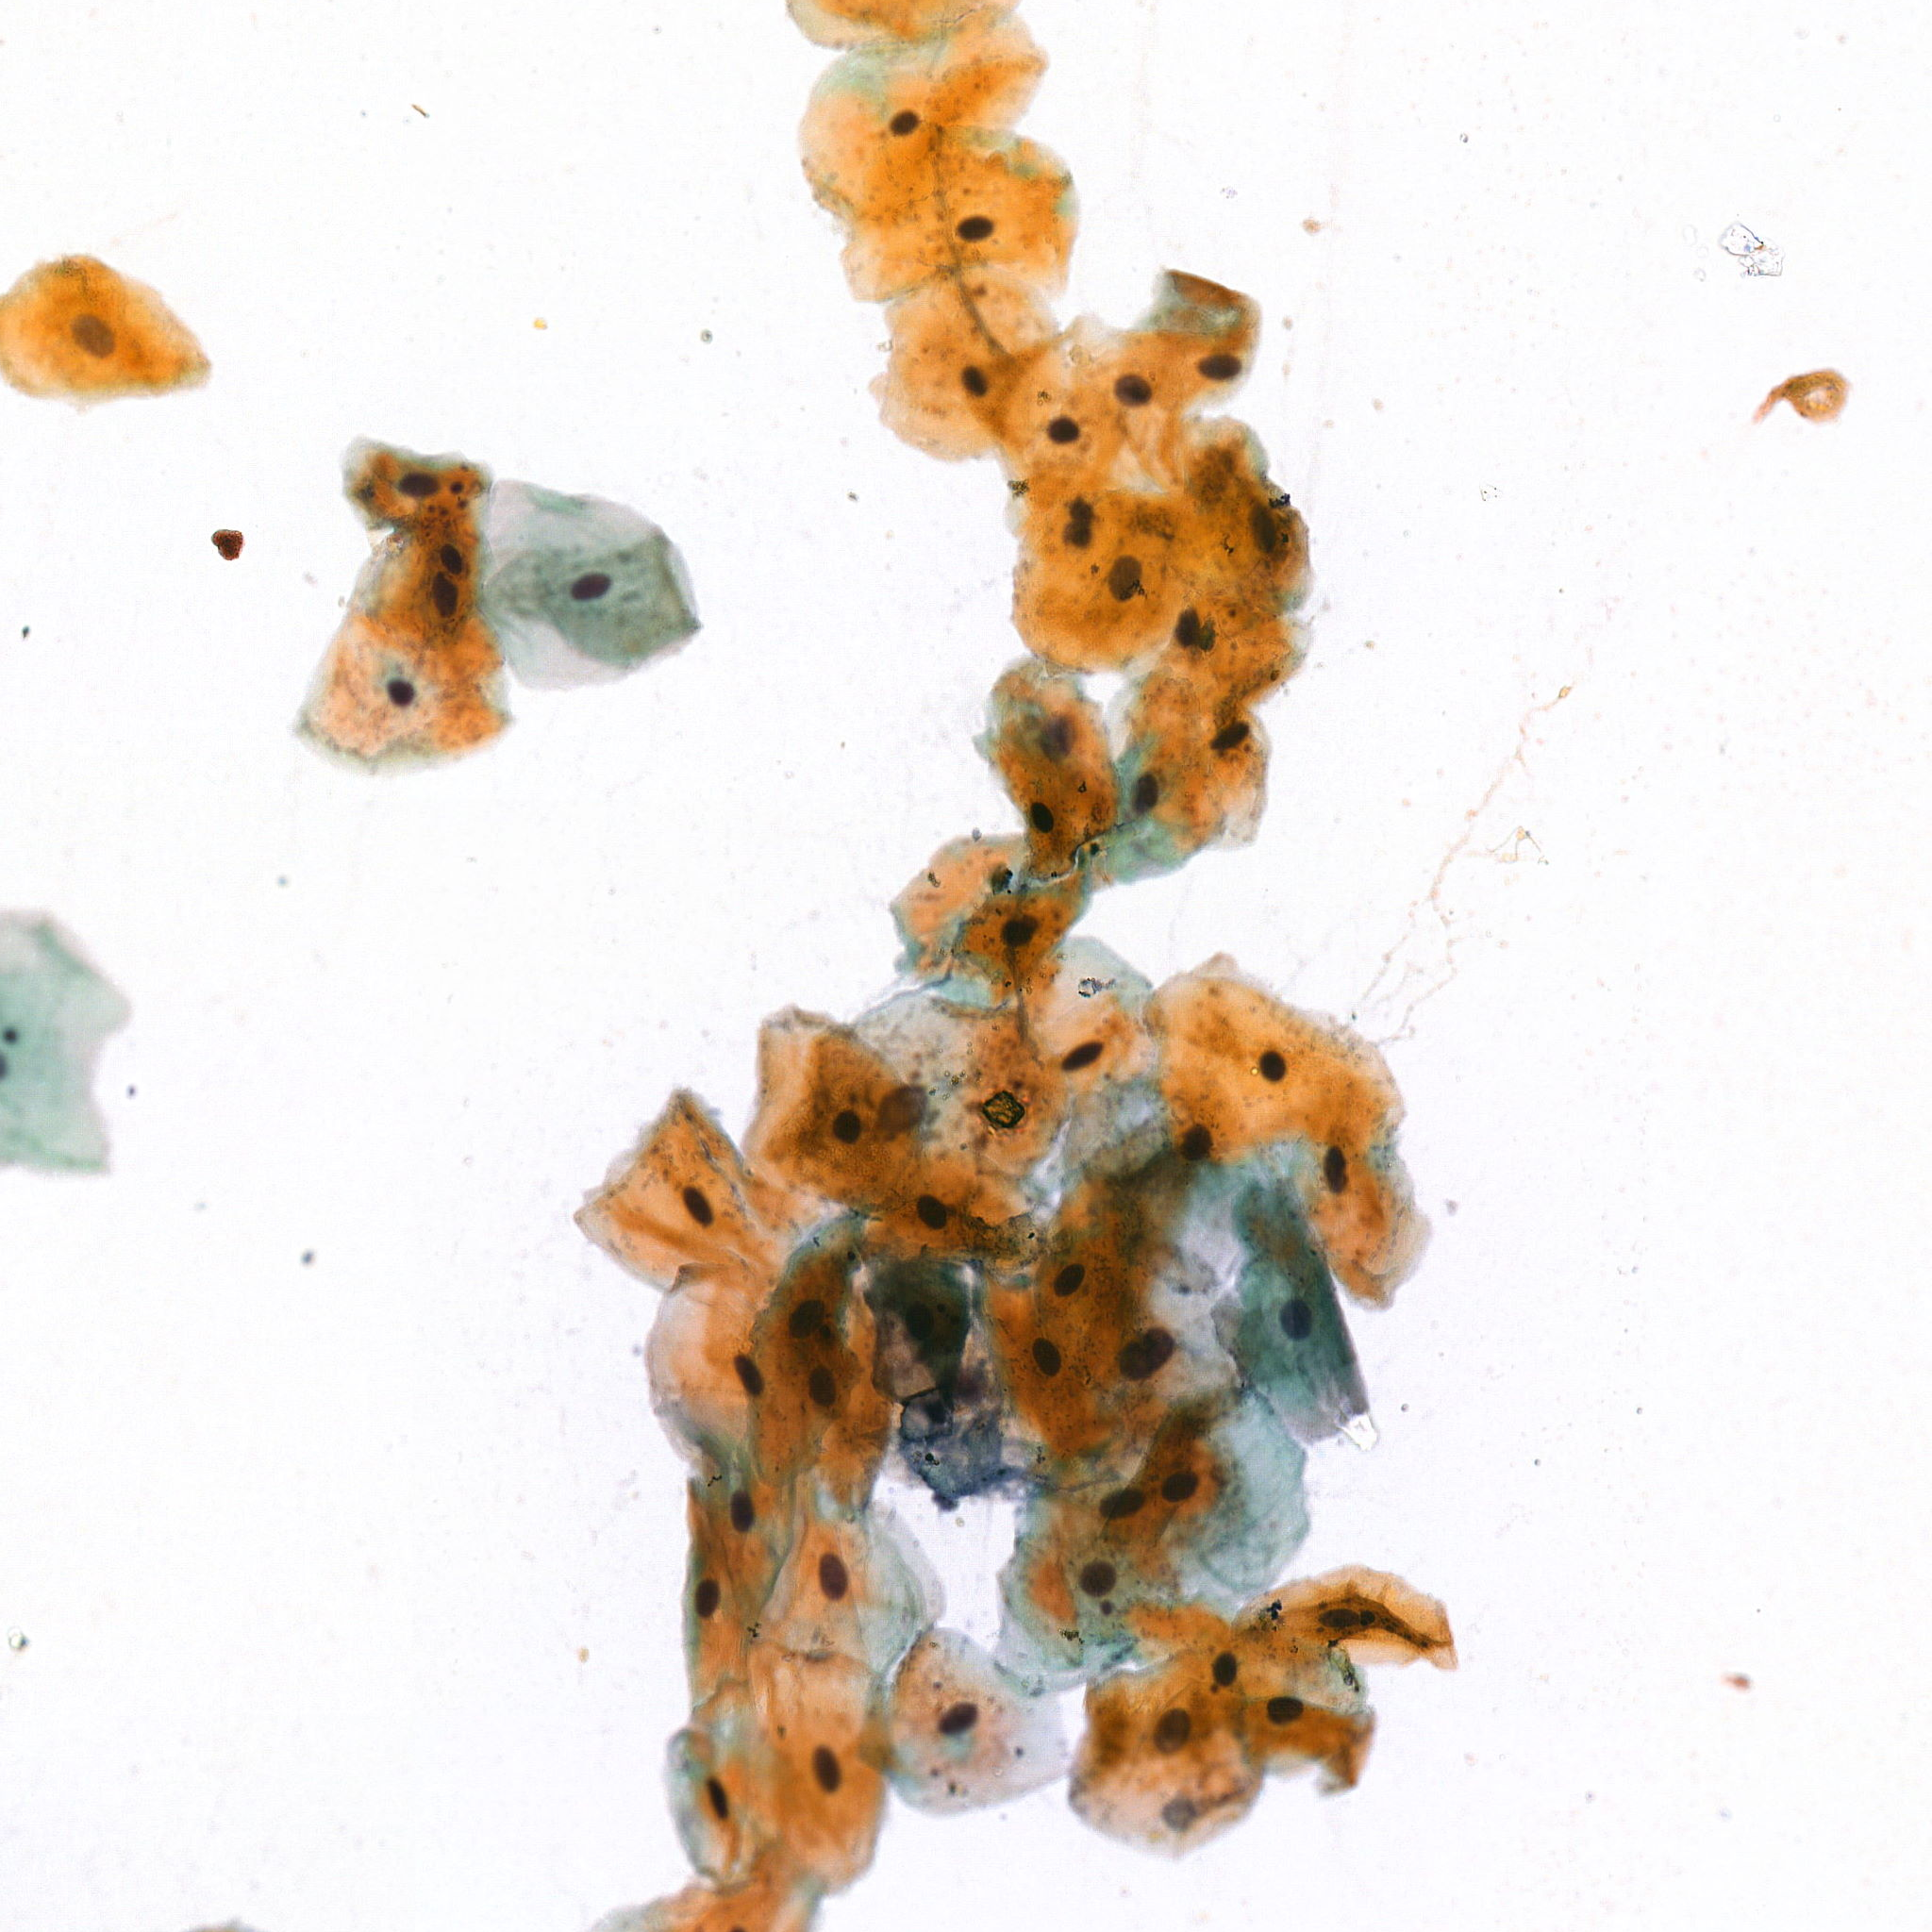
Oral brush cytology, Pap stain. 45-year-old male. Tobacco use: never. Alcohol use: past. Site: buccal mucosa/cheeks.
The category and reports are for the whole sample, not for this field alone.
Cytological category of the sample: I of IV, normal or benign squamous epithelial cells, no cytological atypia.
Original report on the patient: Absence of atypical or abnormal cells.
Later read of this slide: NILM.
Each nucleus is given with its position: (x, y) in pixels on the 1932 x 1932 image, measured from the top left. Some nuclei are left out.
Nuclei: (904, 123); (976, 228); (93, 336); (1219, 366); (974, 382); (1134, 390); (1063, 430); (418, 484); (1124, 578); (591, 587); (444, 595); (400, 693); (1230, 735); (1058, 738); (1146, 793); (1042, 818); (1020, 931); (1083, 1056); (1272, 1066); (902, 1108); (848, 1126); (1197, 1142); (1335, 1171); (697, 1207); (932, 1211); (1070, 1280); (807, 1319); (1296, 1319); (1146, 1353); (1047, 1357); (749, 1375); (822, 1386); (1180, 1486); (1123, 1504); (742, 1512); (833, 1577); (1099, 1579); (707, 1598); (1339, 1618); (1225, 1669); (1286, 1711); (958, 1719); (1172, 1731); (826, 1769); (717, 1798)